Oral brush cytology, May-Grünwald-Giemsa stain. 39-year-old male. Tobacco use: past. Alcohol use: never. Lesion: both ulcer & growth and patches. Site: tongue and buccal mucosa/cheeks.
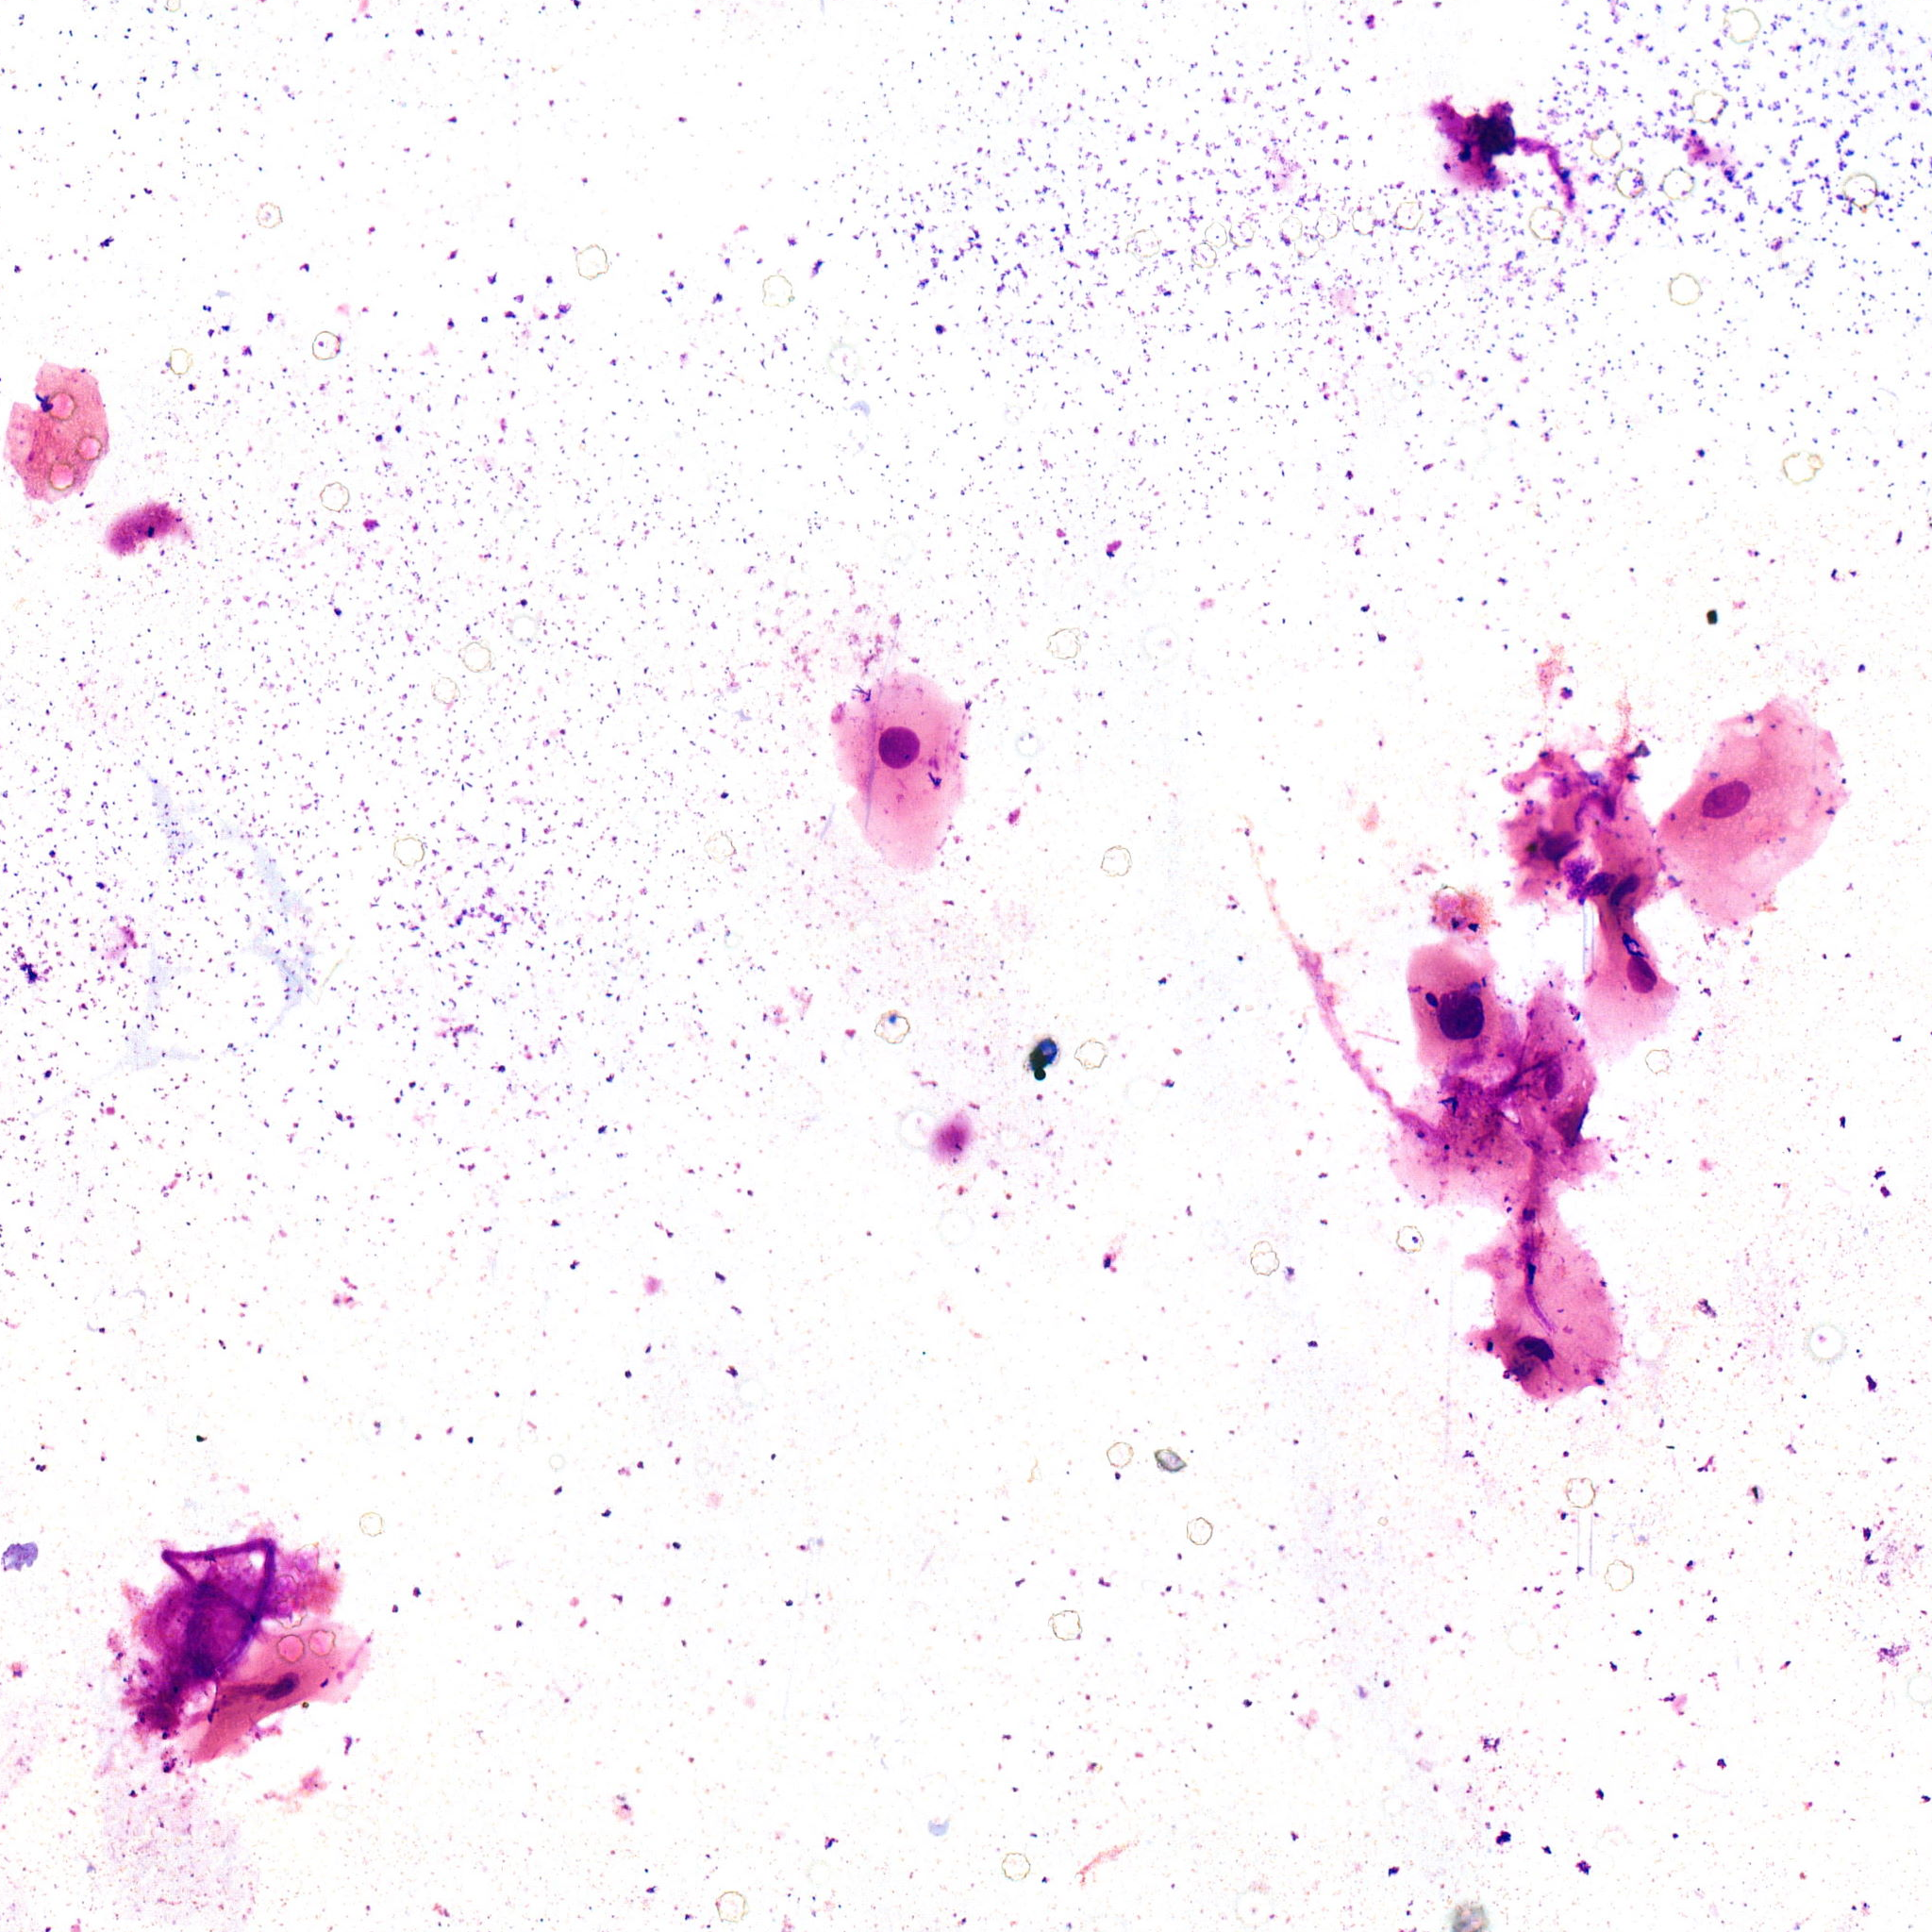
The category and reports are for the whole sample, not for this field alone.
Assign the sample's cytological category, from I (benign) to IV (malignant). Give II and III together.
Category IV: malignant cells.
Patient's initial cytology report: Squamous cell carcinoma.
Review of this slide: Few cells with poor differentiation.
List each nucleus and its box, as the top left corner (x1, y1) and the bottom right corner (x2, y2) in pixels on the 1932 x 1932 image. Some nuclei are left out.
Nuclei: x1=877, y1=726, x2=919, y2=769; x1=1701, y1=780, x2=1750, y2=817; x1=1435, y1=988, x2=1484, y2=1039; x1=263, y1=1674, x2=300, y2=1700